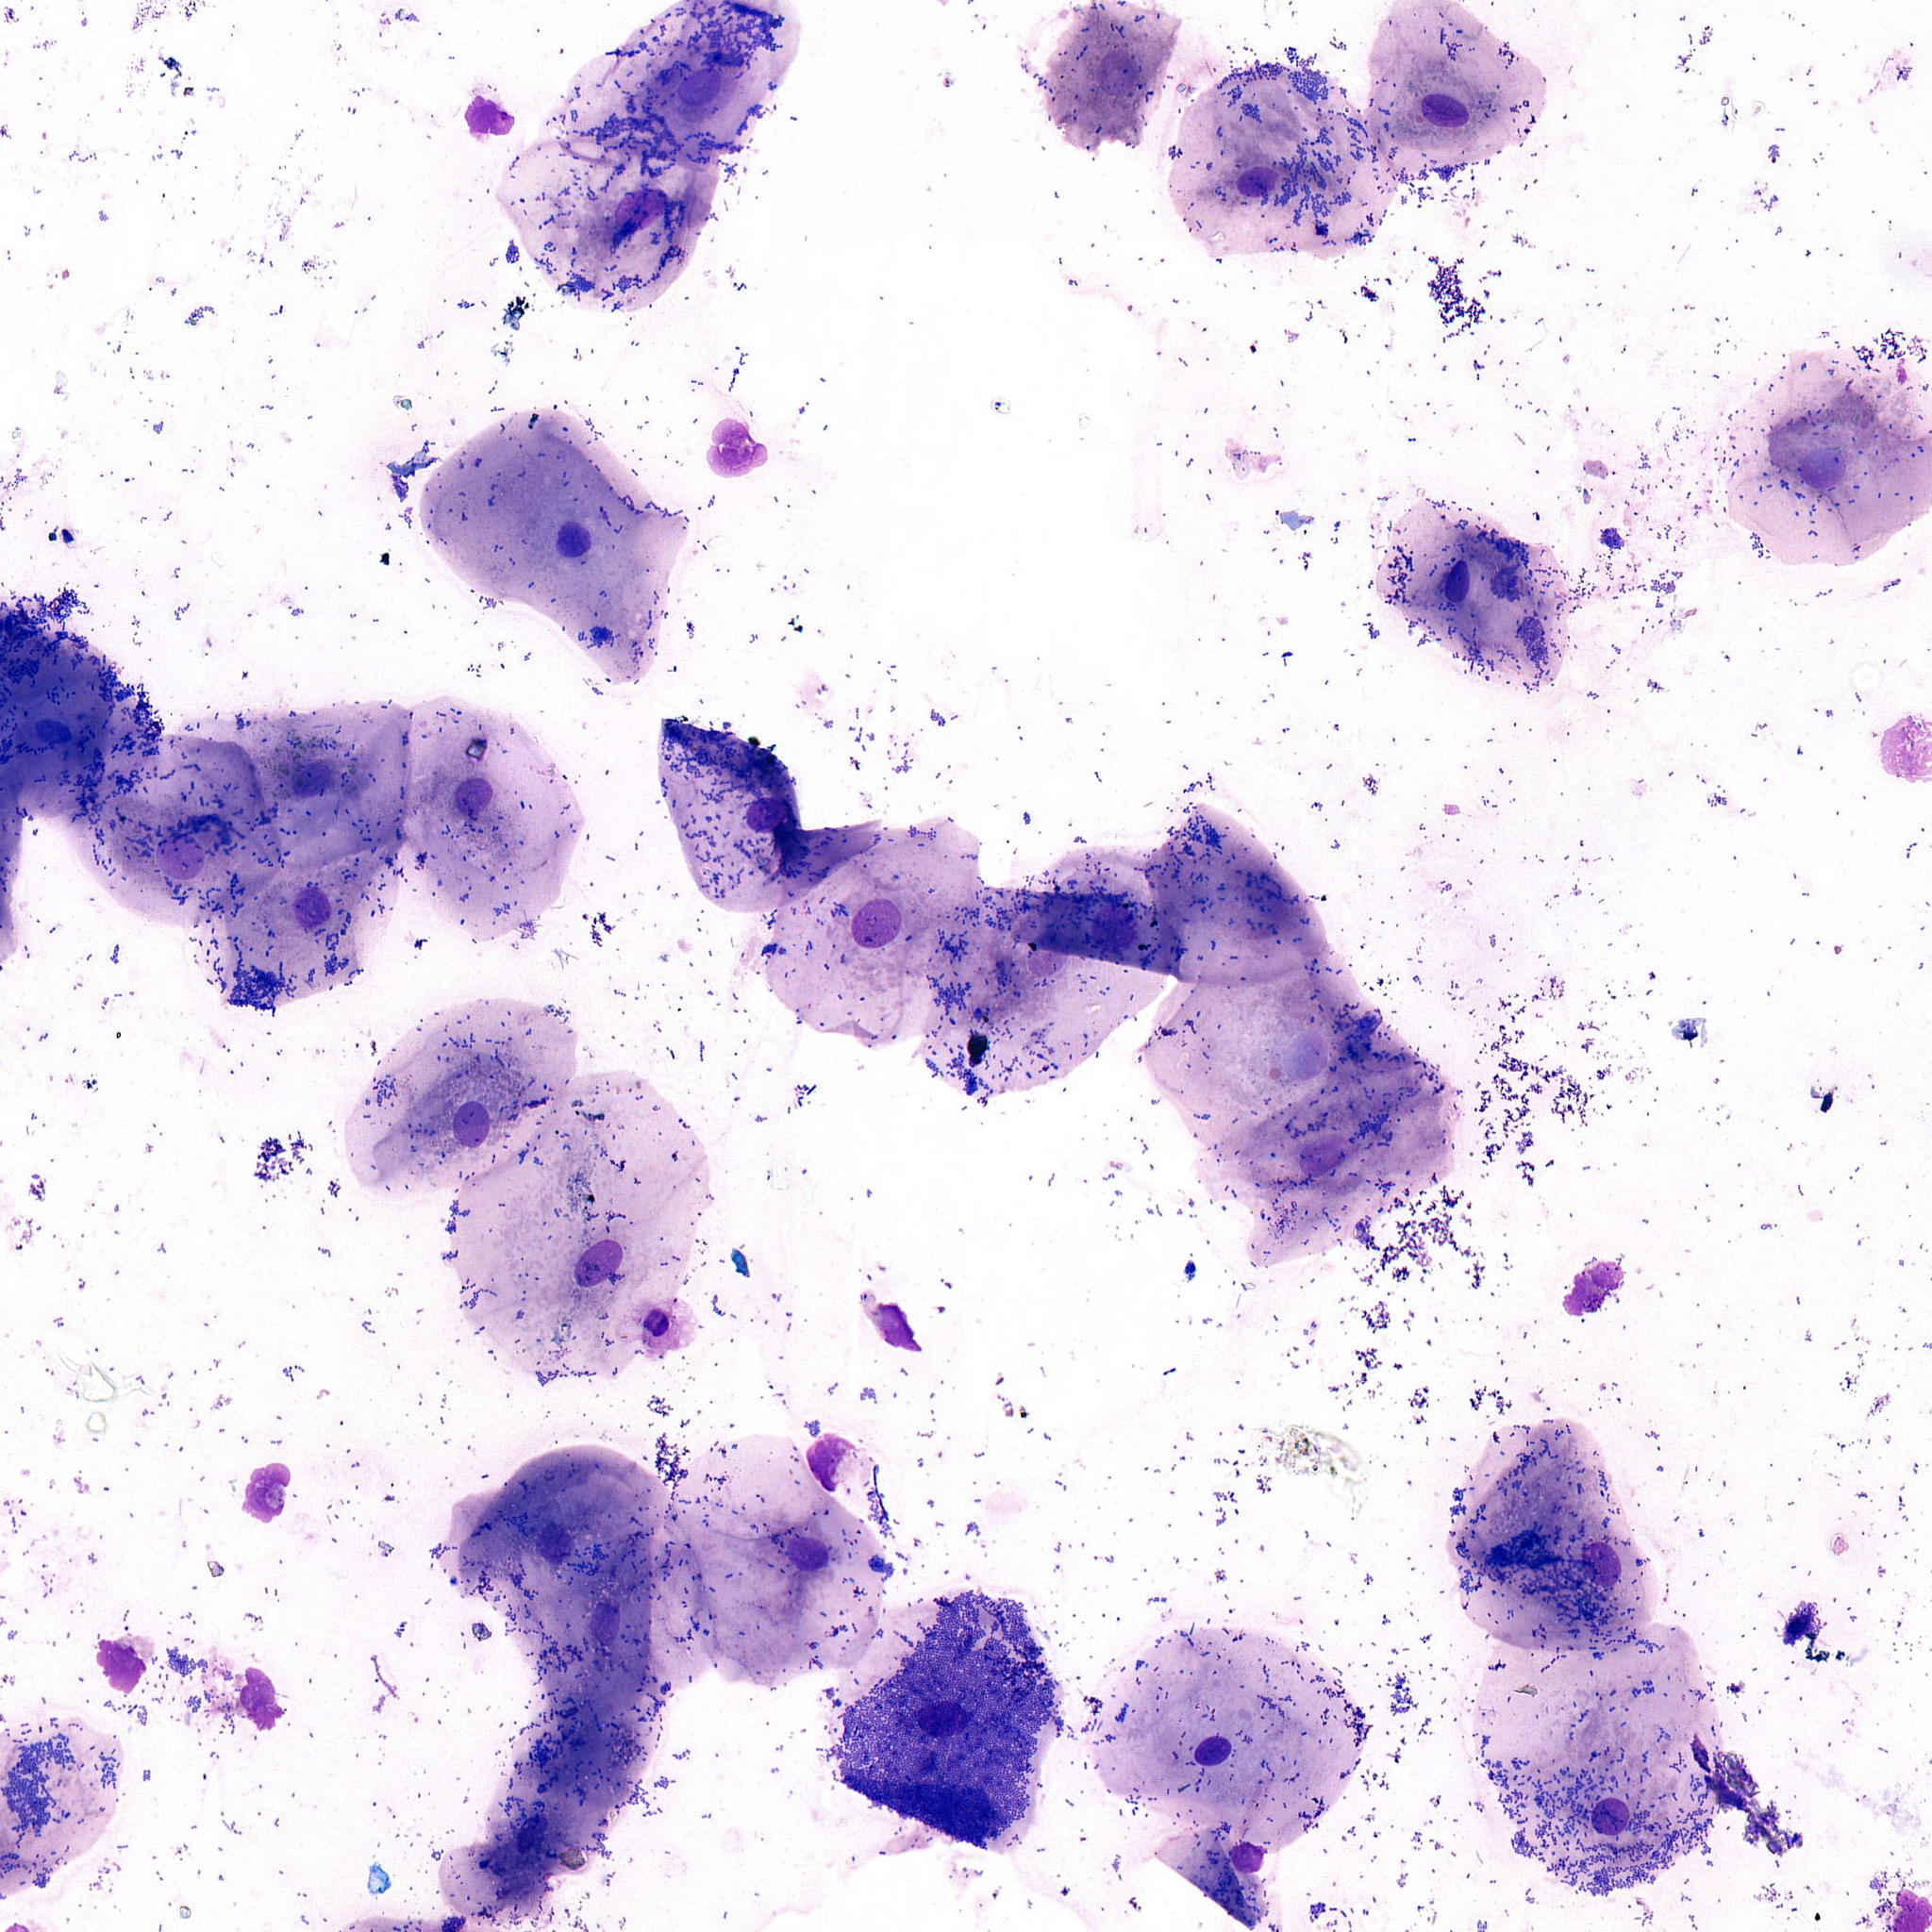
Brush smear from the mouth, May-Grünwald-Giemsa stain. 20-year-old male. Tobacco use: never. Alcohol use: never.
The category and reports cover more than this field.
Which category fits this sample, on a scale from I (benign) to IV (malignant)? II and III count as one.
Category I: normal or benign squamous epithelial cells, no cytological atypia.
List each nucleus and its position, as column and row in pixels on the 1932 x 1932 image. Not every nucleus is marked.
Nuclei: column 1116, row 72; column 700, row 87; column 1445, row 111; column 1256, row 181; column 1822, row 468; column 573, row 539; column 1457, row 581; column 312, row 782; column 474, row 795; column 180, row 856; column 311, row 909; column 876, row 924; column 1046, row 955; column 471, row 1124; column 1323, row 1156; column 599, row 1264; column 556, row 1544; column 807, row 1554; column 1603, row 1564; column 605, row 1622; column 944, row 1719; column 1214, row 1751; column 1610, row 1816
Patient's initial cytology report: Normal.
Review of this slide: Inflammation.